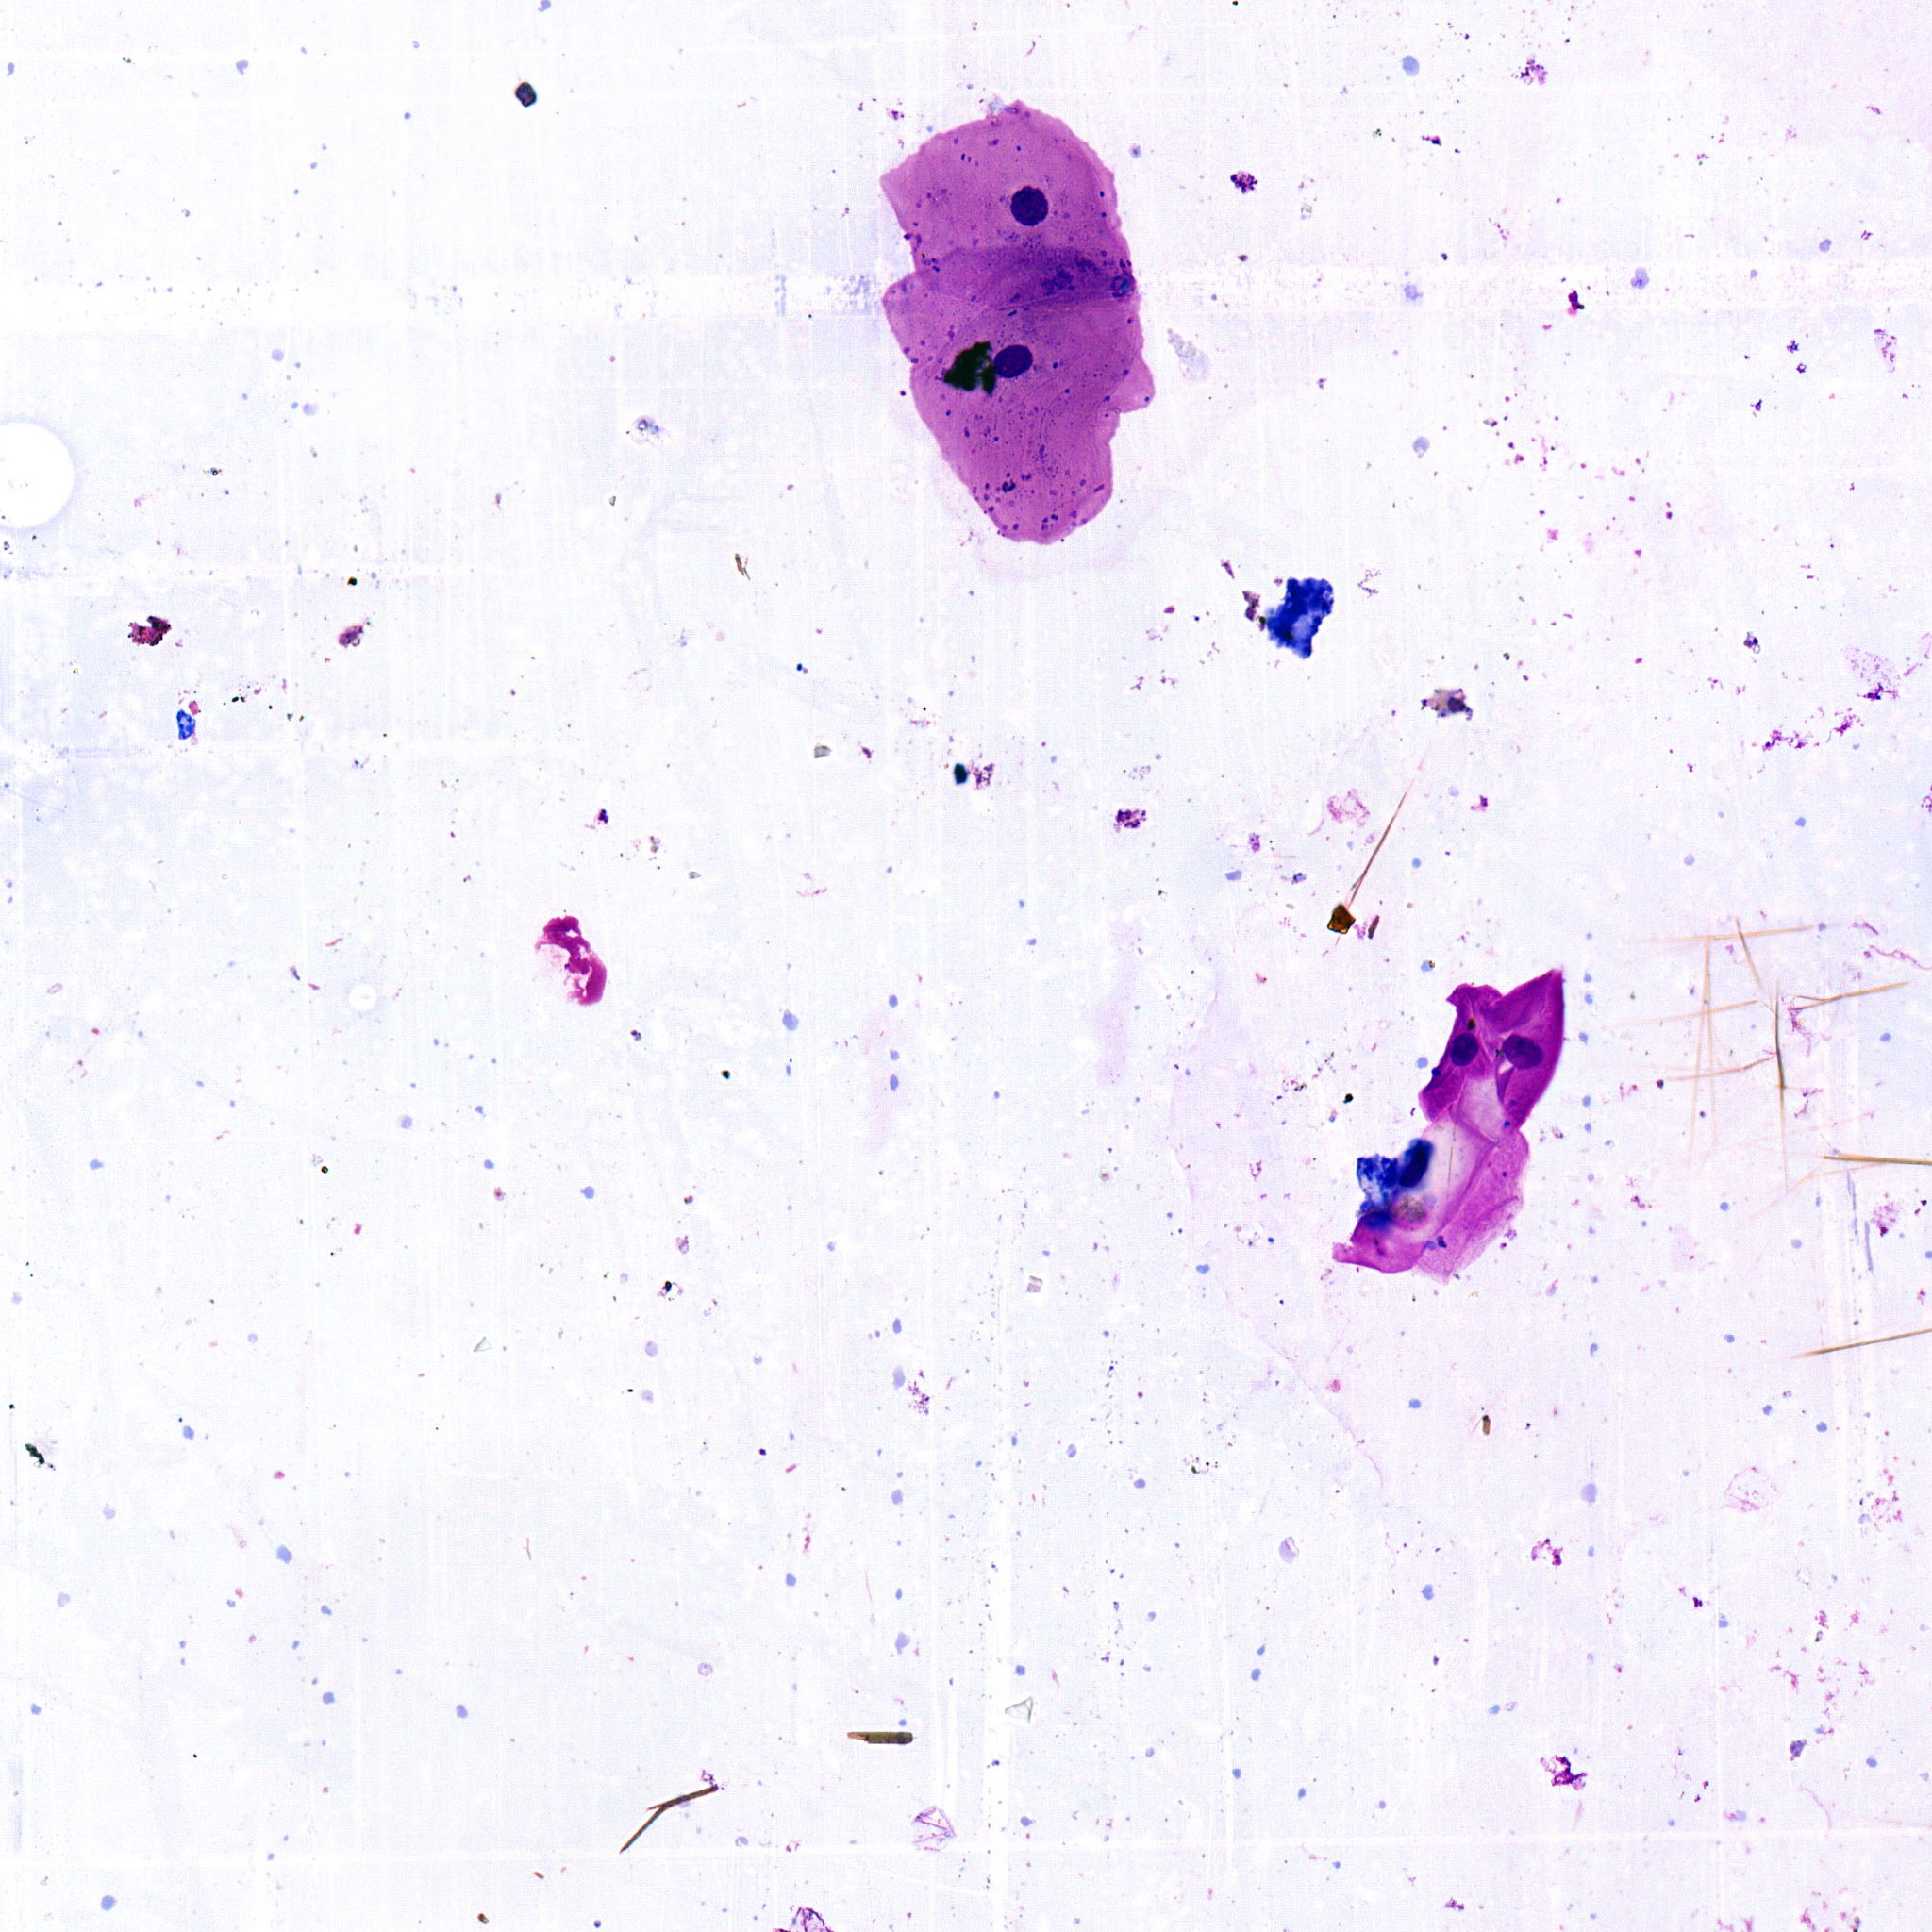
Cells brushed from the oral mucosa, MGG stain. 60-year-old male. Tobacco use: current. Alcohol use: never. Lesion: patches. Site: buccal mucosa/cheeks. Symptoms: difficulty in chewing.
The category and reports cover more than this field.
Cytological category of the sample: I of IV, benign squamous cells without atypia.
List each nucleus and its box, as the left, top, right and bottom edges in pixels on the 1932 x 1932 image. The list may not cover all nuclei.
Nuclei: left=1012, top=184, right=1047, bottom=225; left=993, top=345, right=1033, bottom=379; left=1450, top=1034, right=1478, bottom=1066; left=1502, top=1034, right=1542, bottom=1071
First report, for the patient: Normal.
Second report, for this slide: NILM.